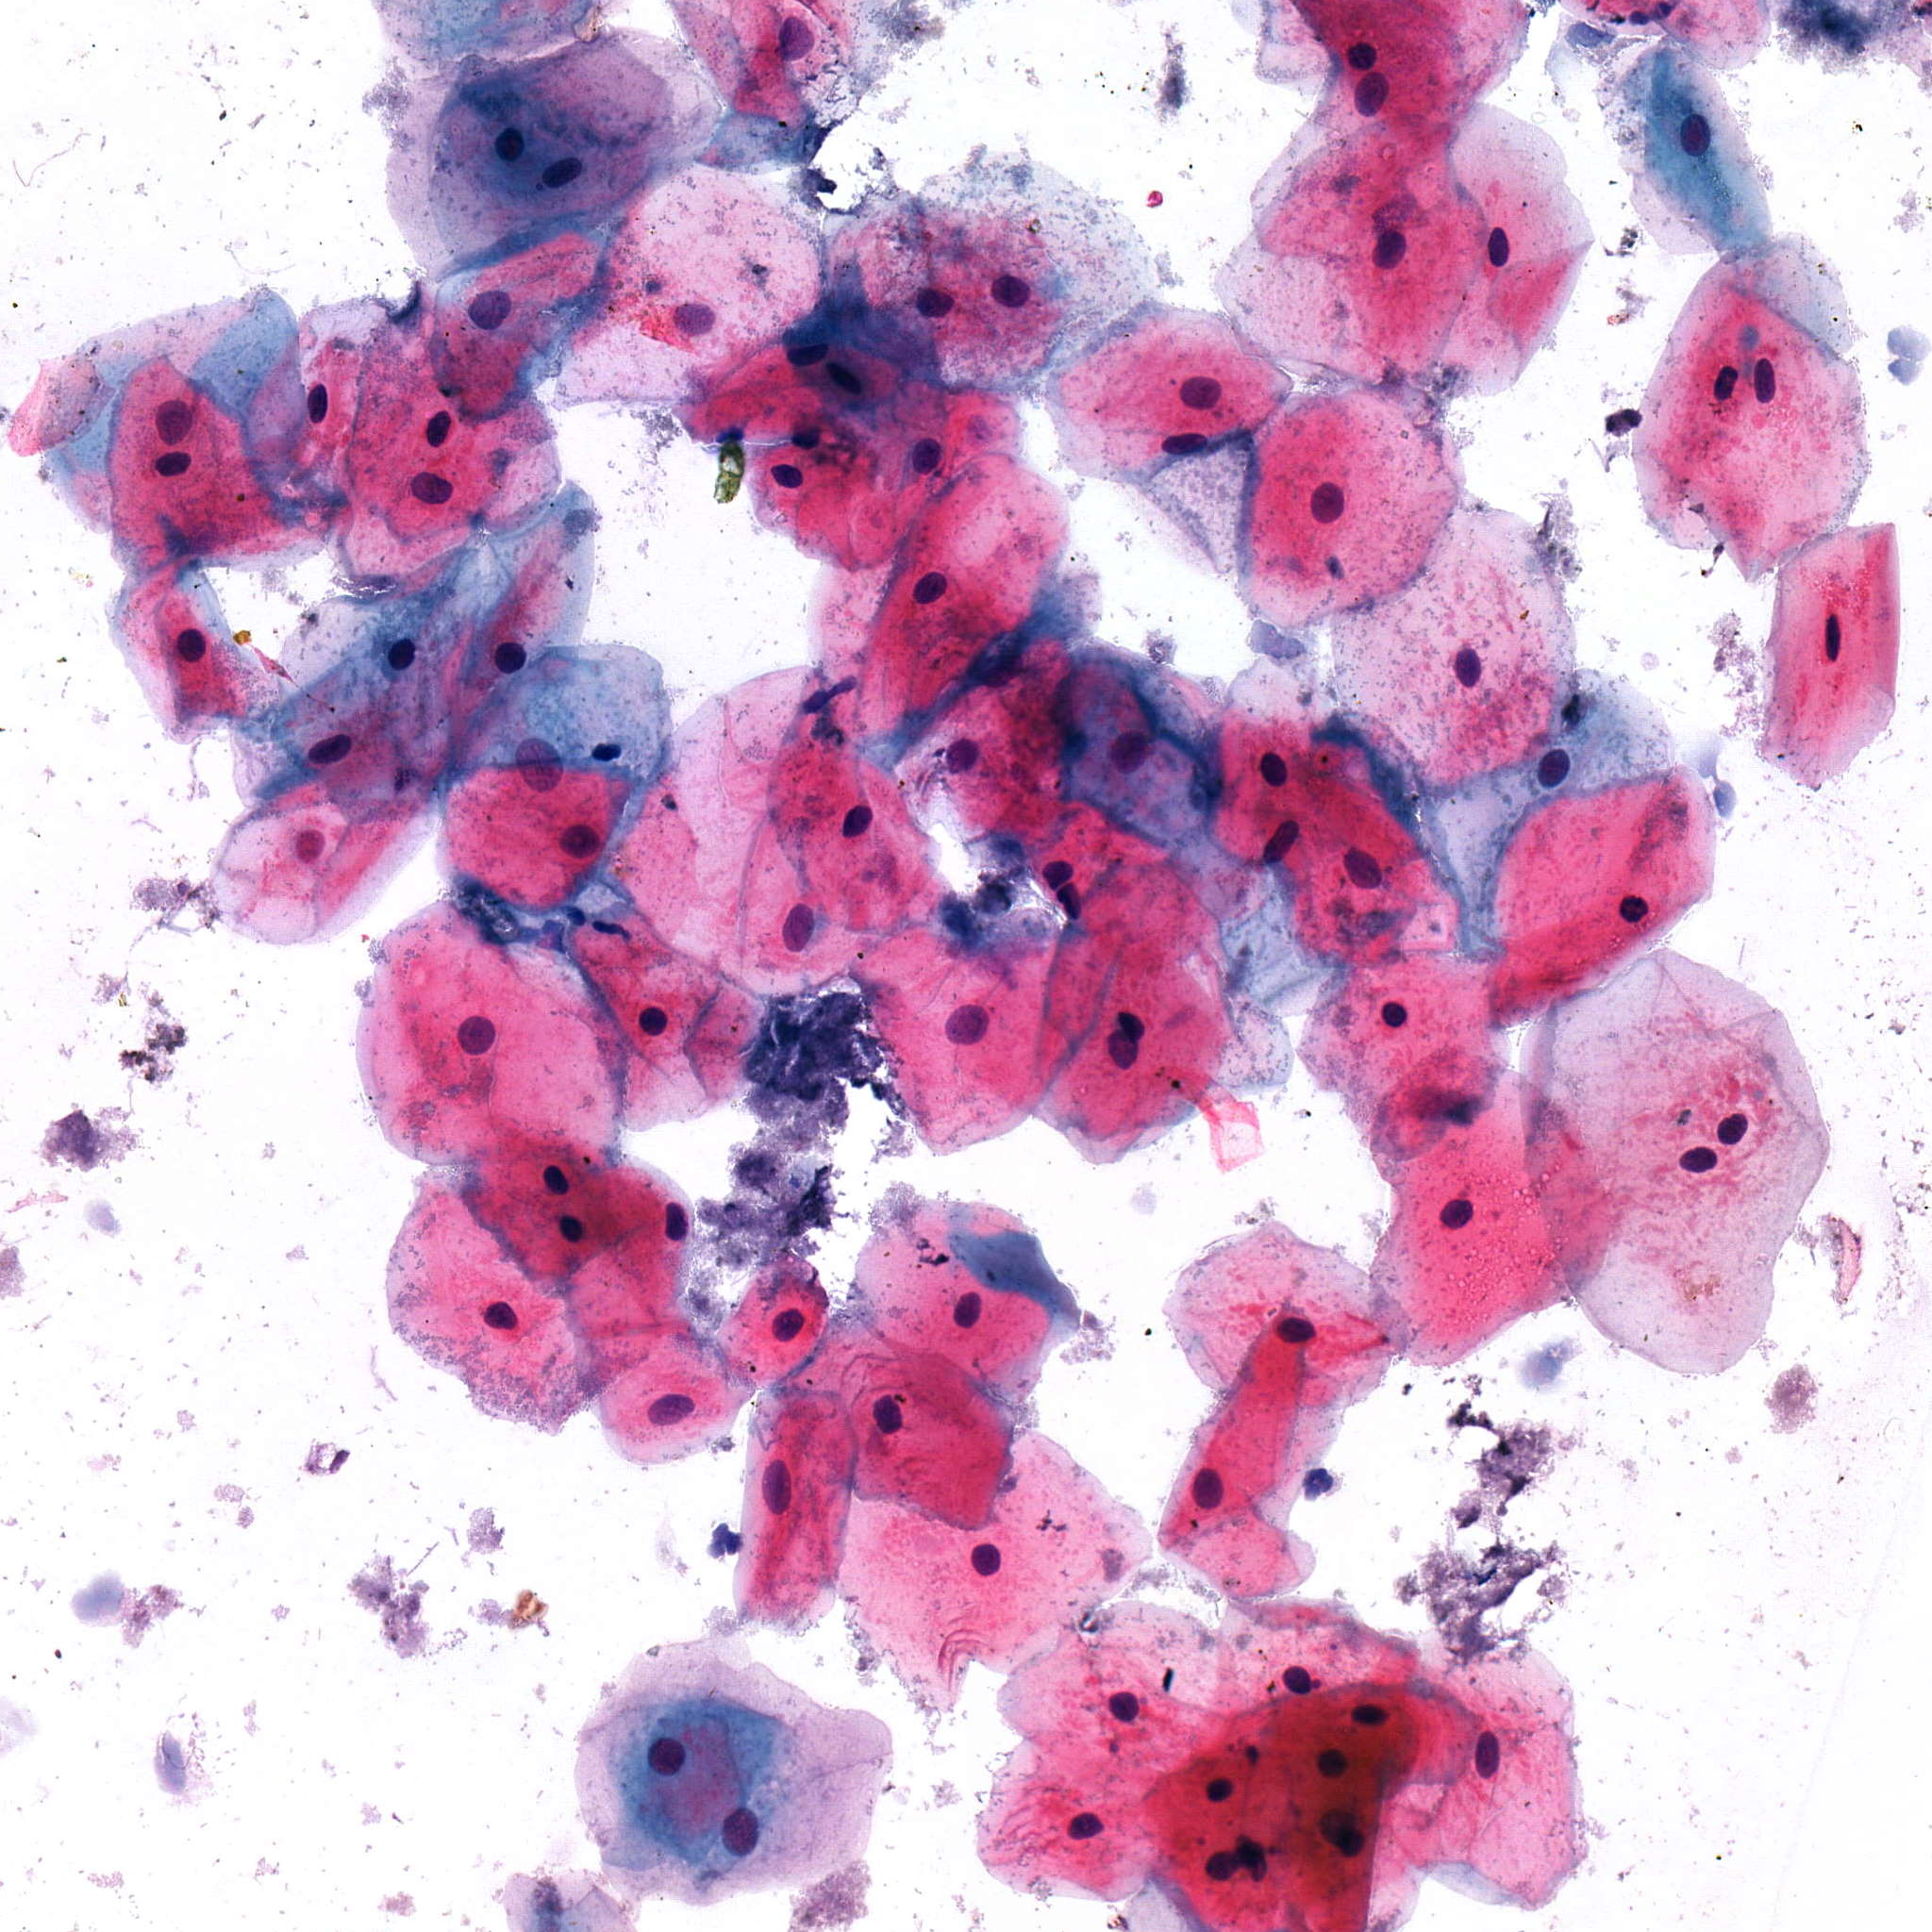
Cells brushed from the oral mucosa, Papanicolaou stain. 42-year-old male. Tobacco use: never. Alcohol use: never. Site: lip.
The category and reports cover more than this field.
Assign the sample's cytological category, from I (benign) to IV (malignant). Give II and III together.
Category I: normal or benign squamous epithelial cells, no cytological atypia.
First report, for the patient: Normal.
Second report, for this slide: NILM.
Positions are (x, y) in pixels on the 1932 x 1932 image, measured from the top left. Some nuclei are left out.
Nuclei: (796, 39); (1362, 56); (1371, 94); (1694, 133); (509, 144); (562, 172); (1498, 246); (1389, 247); (1010, 291); (934, 302); (489, 309); (693, 319); (807, 355); (843, 378); (1764, 380); (1725, 383); (1199, 392); (317, 402); (173, 421); (438, 428); (805, 436); (1183, 443); (925, 455); (172, 463); (785, 475); (432, 487); (1327, 502); (931, 587); (1832, 637); (190, 645); (400, 654); (509, 657); (1467, 666); (328, 749); (1128, 751); (961, 756); (537, 765); (1553, 768); (1273, 769); (858, 821); (1281, 842); (580, 842); (311, 846); (1362, 868); (1057, 874); (1068, 900); (1633, 909); (799, 927); (1393, 1014); (651, 1020); (965, 1023); (476, 1035); (1126, 1040); (1732, 1128); (1698, 1159); (555, 1180); (1456, 1213); (676, 1221); (571, 1228); (967, 1309); (499, 1315); (787, 1324); (1294, 1329); (671, 1409); (887, 1414); (776, 1486); (1207, 1488); (985, 1559); (1296, 1680); (1124, 1707); (1369, 1715); (1487, 1755); (666, 1756); (1332, 1763); (1219, 1789); (1085, 1825); (740, 1831); (1349, 1840)